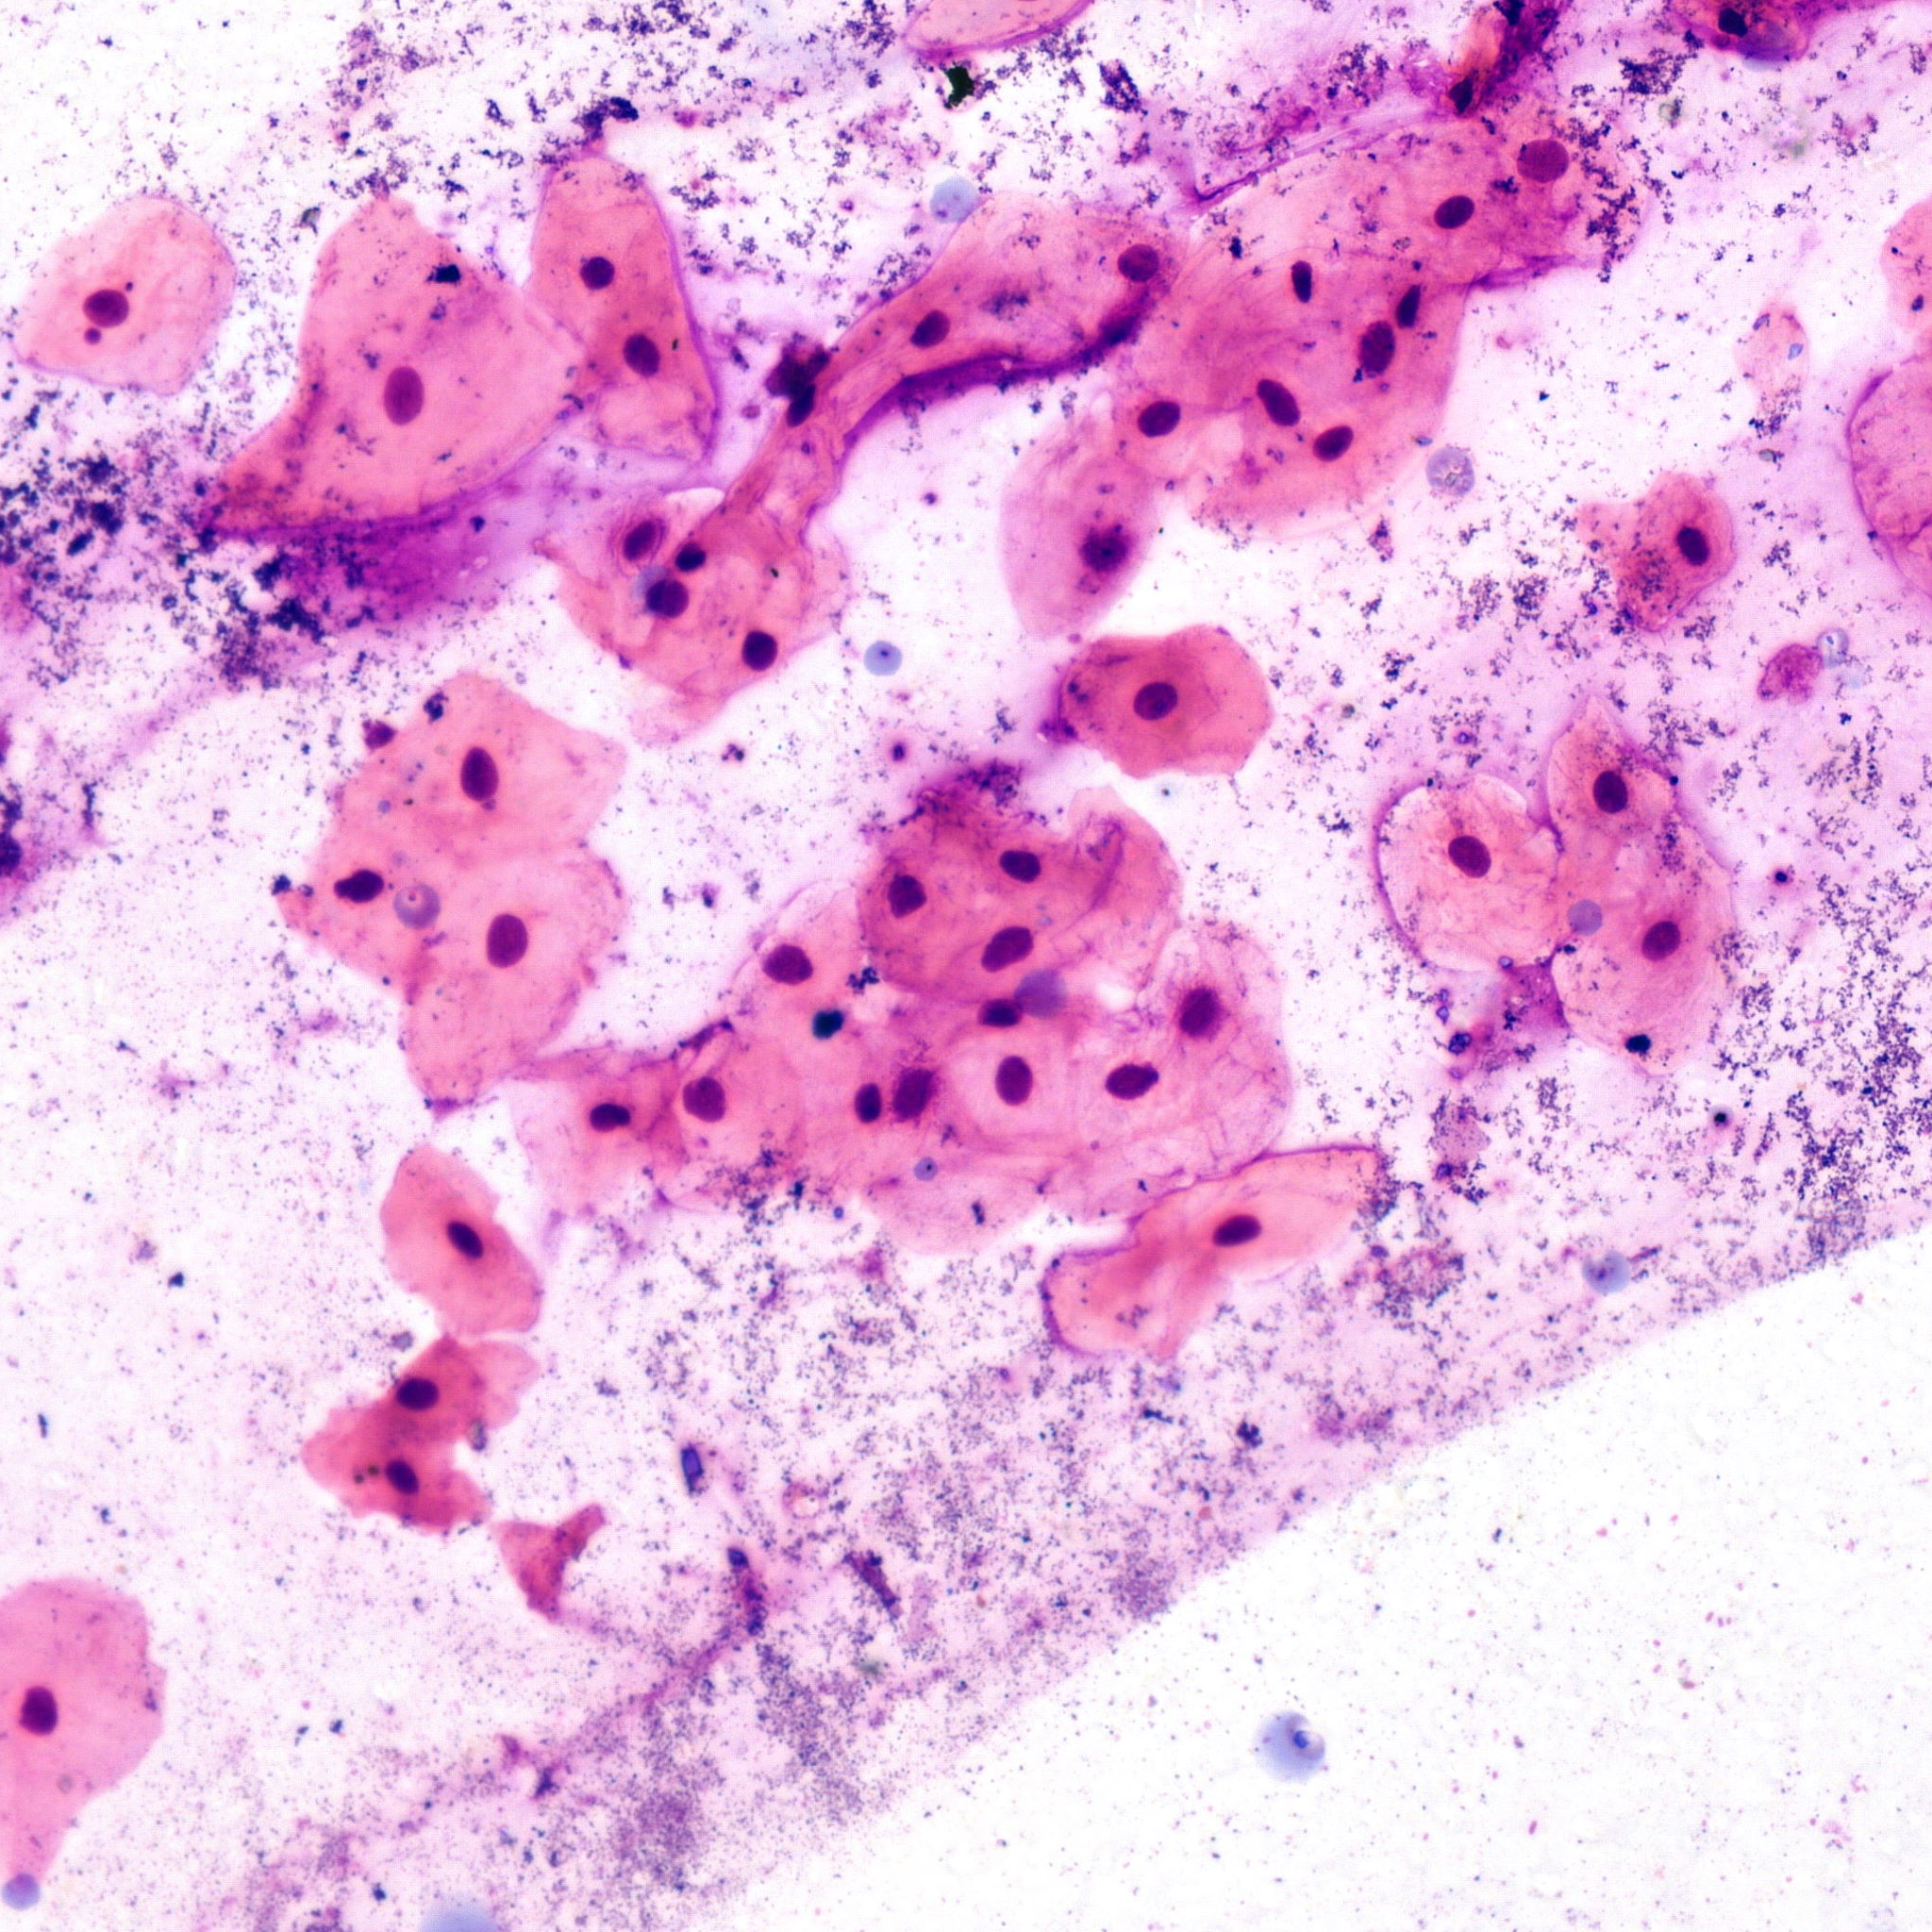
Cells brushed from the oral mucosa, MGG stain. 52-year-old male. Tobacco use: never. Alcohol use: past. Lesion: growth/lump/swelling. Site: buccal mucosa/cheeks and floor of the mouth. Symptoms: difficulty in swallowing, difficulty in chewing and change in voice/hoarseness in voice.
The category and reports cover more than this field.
Cytological category of the sample: I of IV, benign squamous cells without atypia.
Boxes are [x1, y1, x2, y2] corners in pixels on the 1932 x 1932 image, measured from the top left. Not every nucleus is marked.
Nuclei: [1517, 138, 1569, 182]; [1433, 194, 1474, 228]; [1116, 243, 1158, 281]; [578, 255, 614, 290]; [82, 289, 128, 327]; [910, 309, 949, 347]; [1357, 321, 1394, 376]; [622, 332, 659, 376]; [382, 365, 424, 425]; [1256, 378, 1299, 425]; [1137, 400, 1179, 437]; [1312, 425, 1353, 460]; [621, 518, 658, 560]; [1675, 525, 1708, 564]; [1078, 523, 1131, 574]; [643, 576, 689, 619]; [740, 629, 778, 672]; [1130, 679, 1178, 721]; [458, 745, 499, 807]; [1591, 770, 1628, 813]; [1446, 833, 1491, 876]; [998, 849, 1041, 882]; [884, 872, 925, 916]; [1566, 898, 1602, 935]; [485, 912, 528, 967]; [1641, 919, 1680, 960]; [979, 924, 1033, 971]; [761, 941, 813, 984]; [1175, 984, 1226, 1037]; [994, 1054, 1033, 1105]; [1104, 1062, 1158, 1099]; [891, 1066, 933, 1119]; [680, 1074, 725, 1122]; [587, 1101, 630, 1132]; [1211, 1211, 1260, 1246]; [444, 1218, 483, 1258]; [393, 1375, 438, 1410]; [382, 1457, 420, 1493]; [17, 1683, 58, 1735]
First report, for the patient: Normal.
Second report, for this slide: Normal.